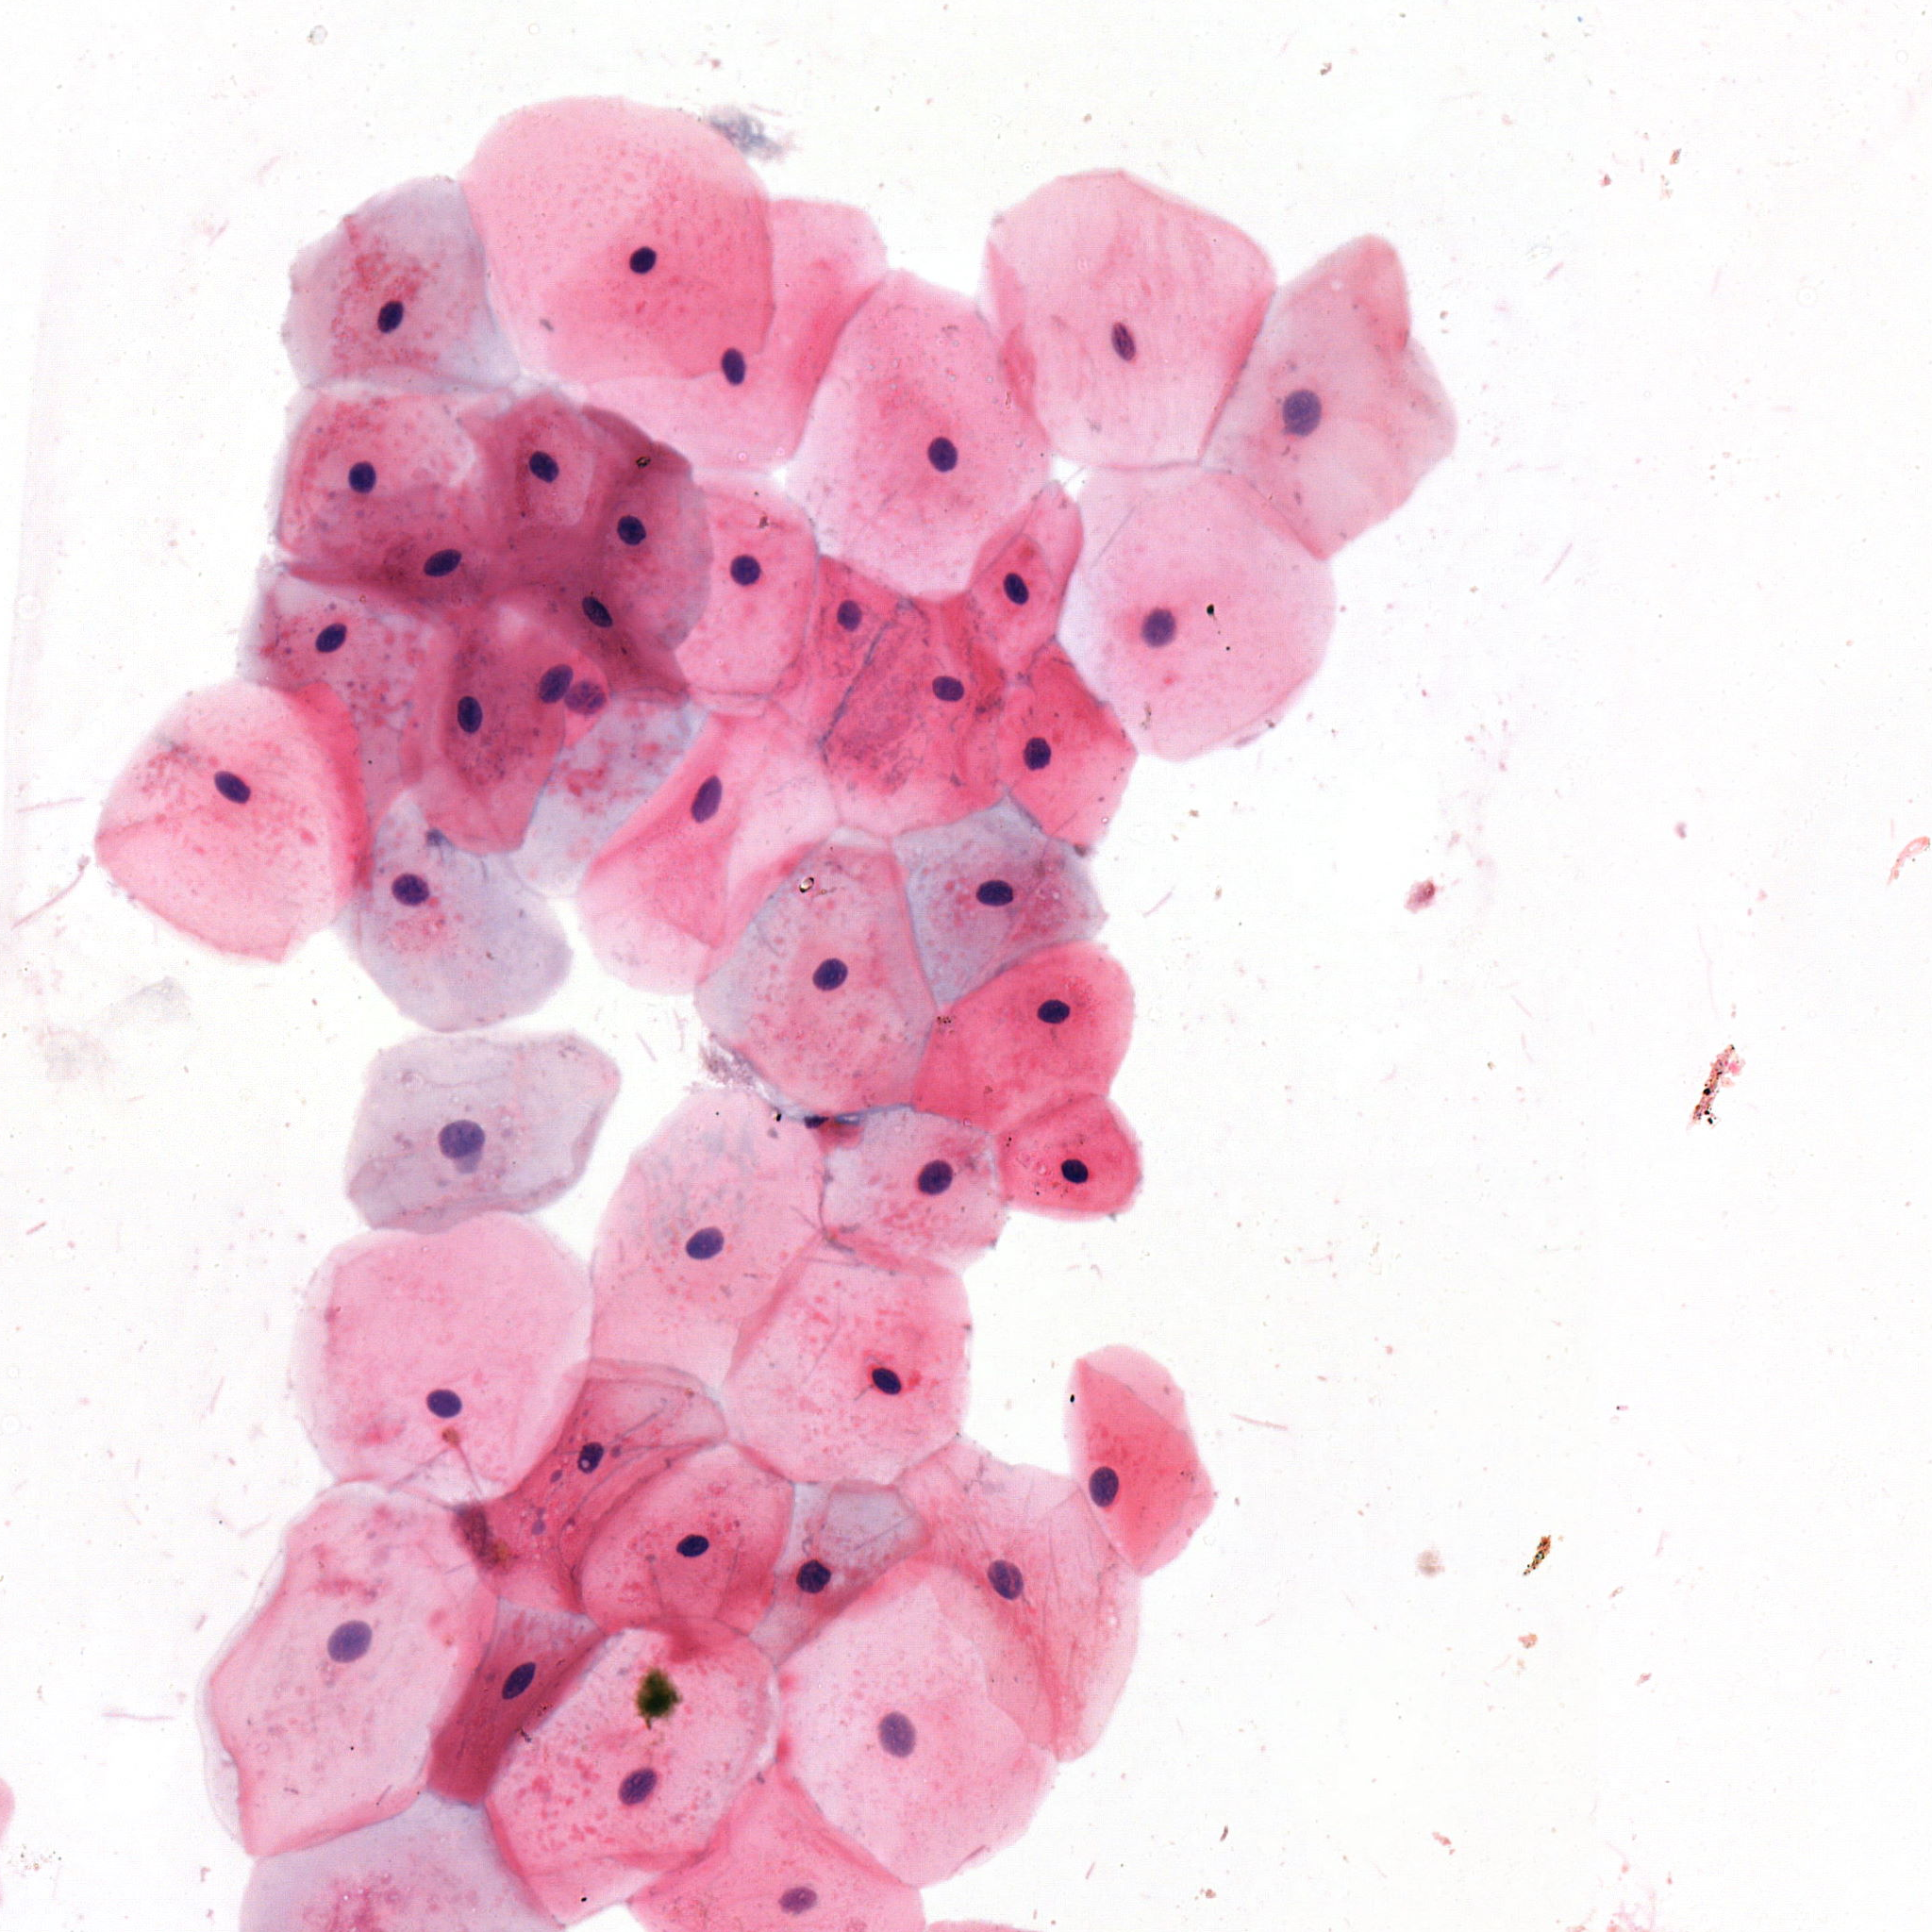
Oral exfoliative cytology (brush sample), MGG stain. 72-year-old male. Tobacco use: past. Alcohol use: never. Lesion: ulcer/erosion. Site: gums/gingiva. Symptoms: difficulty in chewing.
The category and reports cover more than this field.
The sample was graded category I on a scale from I to IV: benign squamous cells without atypia.
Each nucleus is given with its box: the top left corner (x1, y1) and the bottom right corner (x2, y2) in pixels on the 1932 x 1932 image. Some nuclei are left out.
Nuclei: x1=630, y1=245, x2=657, y2=274; x1=377, y1=299, x2=405, y2=334; x1=1110, y1=319, x2=1137, y2=362; x1=720, y1=346, x2=745, y2=385; x1=1282, y1=389, x2=1321, y2=436; x1=927, y1=436, x2=958, y2=474; x1=527, y1=452, x2=558, y2=484; x1=349, y1=459, x2=376, y2=495; x1=617, y1=515, x2=644, y2=546; x1=424, y1=547, x2=460, y2=577; x1=729, y1=554, x2=761, y2=587; x1=1002, y1=571, x2=1029, y2=606; x1=582, y1=596, x2=612, y2=627; x1=838, y1=600, x2=862, y2=630; x1=1141, y1=608, x2=1175, y2=649; x1=315, y1=623, x2=347, y2=654; x1=539, y1=664, x2=573, y2=702; x1=929, y1=675, x2=964, y2=702; x1=564, y1=680, x2=607, y2=715; x1=457, y1=695, x2=483, y2=737; x1=1023, y1=737, x2=1051, y2=770; x1=211, y1=771, x2=251, y2=806; x1=692, y1=774, x2=724, y2=822; x1=390, y1=872, x2=428, y2=907; x1=975, y1=879, x2=1014, y2=906; x1=812, y1=958, x2=847, y2=991; x1=1036, y1=999, x2=1070, y2=1024; x1=439, y1=1120, x2=486, y2=1159; x1=1060, y1=1158, x2=1088, y2=1184; x1=917, y1=1158, x2=953, y2=1197; x1=686, y1=1224, x2=724, y2=1260; x1=871, y1=1367, x2=902, y2=1395; x1=425, y1=1388, x2=462, y2=1419; x1=576, y1=1441, x2=602, y2=1475; x1=1088, y1=1465, x2=1119, y2=1508; x1=675, y1=1534, x2=709, y2=1557; x1=796, y1=1559, x2=831, y2=1594; x1=987, y1=1558, x2=1024, y2=1602; x1=325, y1=1619, x2=373, y2=1662; x1=501, y1=1660, x2=536, y2=1701; x1=877, y1=1712, x2=918, y2=1758; x1=619, y1=1767, x2=658, y2=1804; x1=778, y1=1889, x2=818, y2=1913
Patient's initial cytology report: Normal.
Review of this slide: NILM.